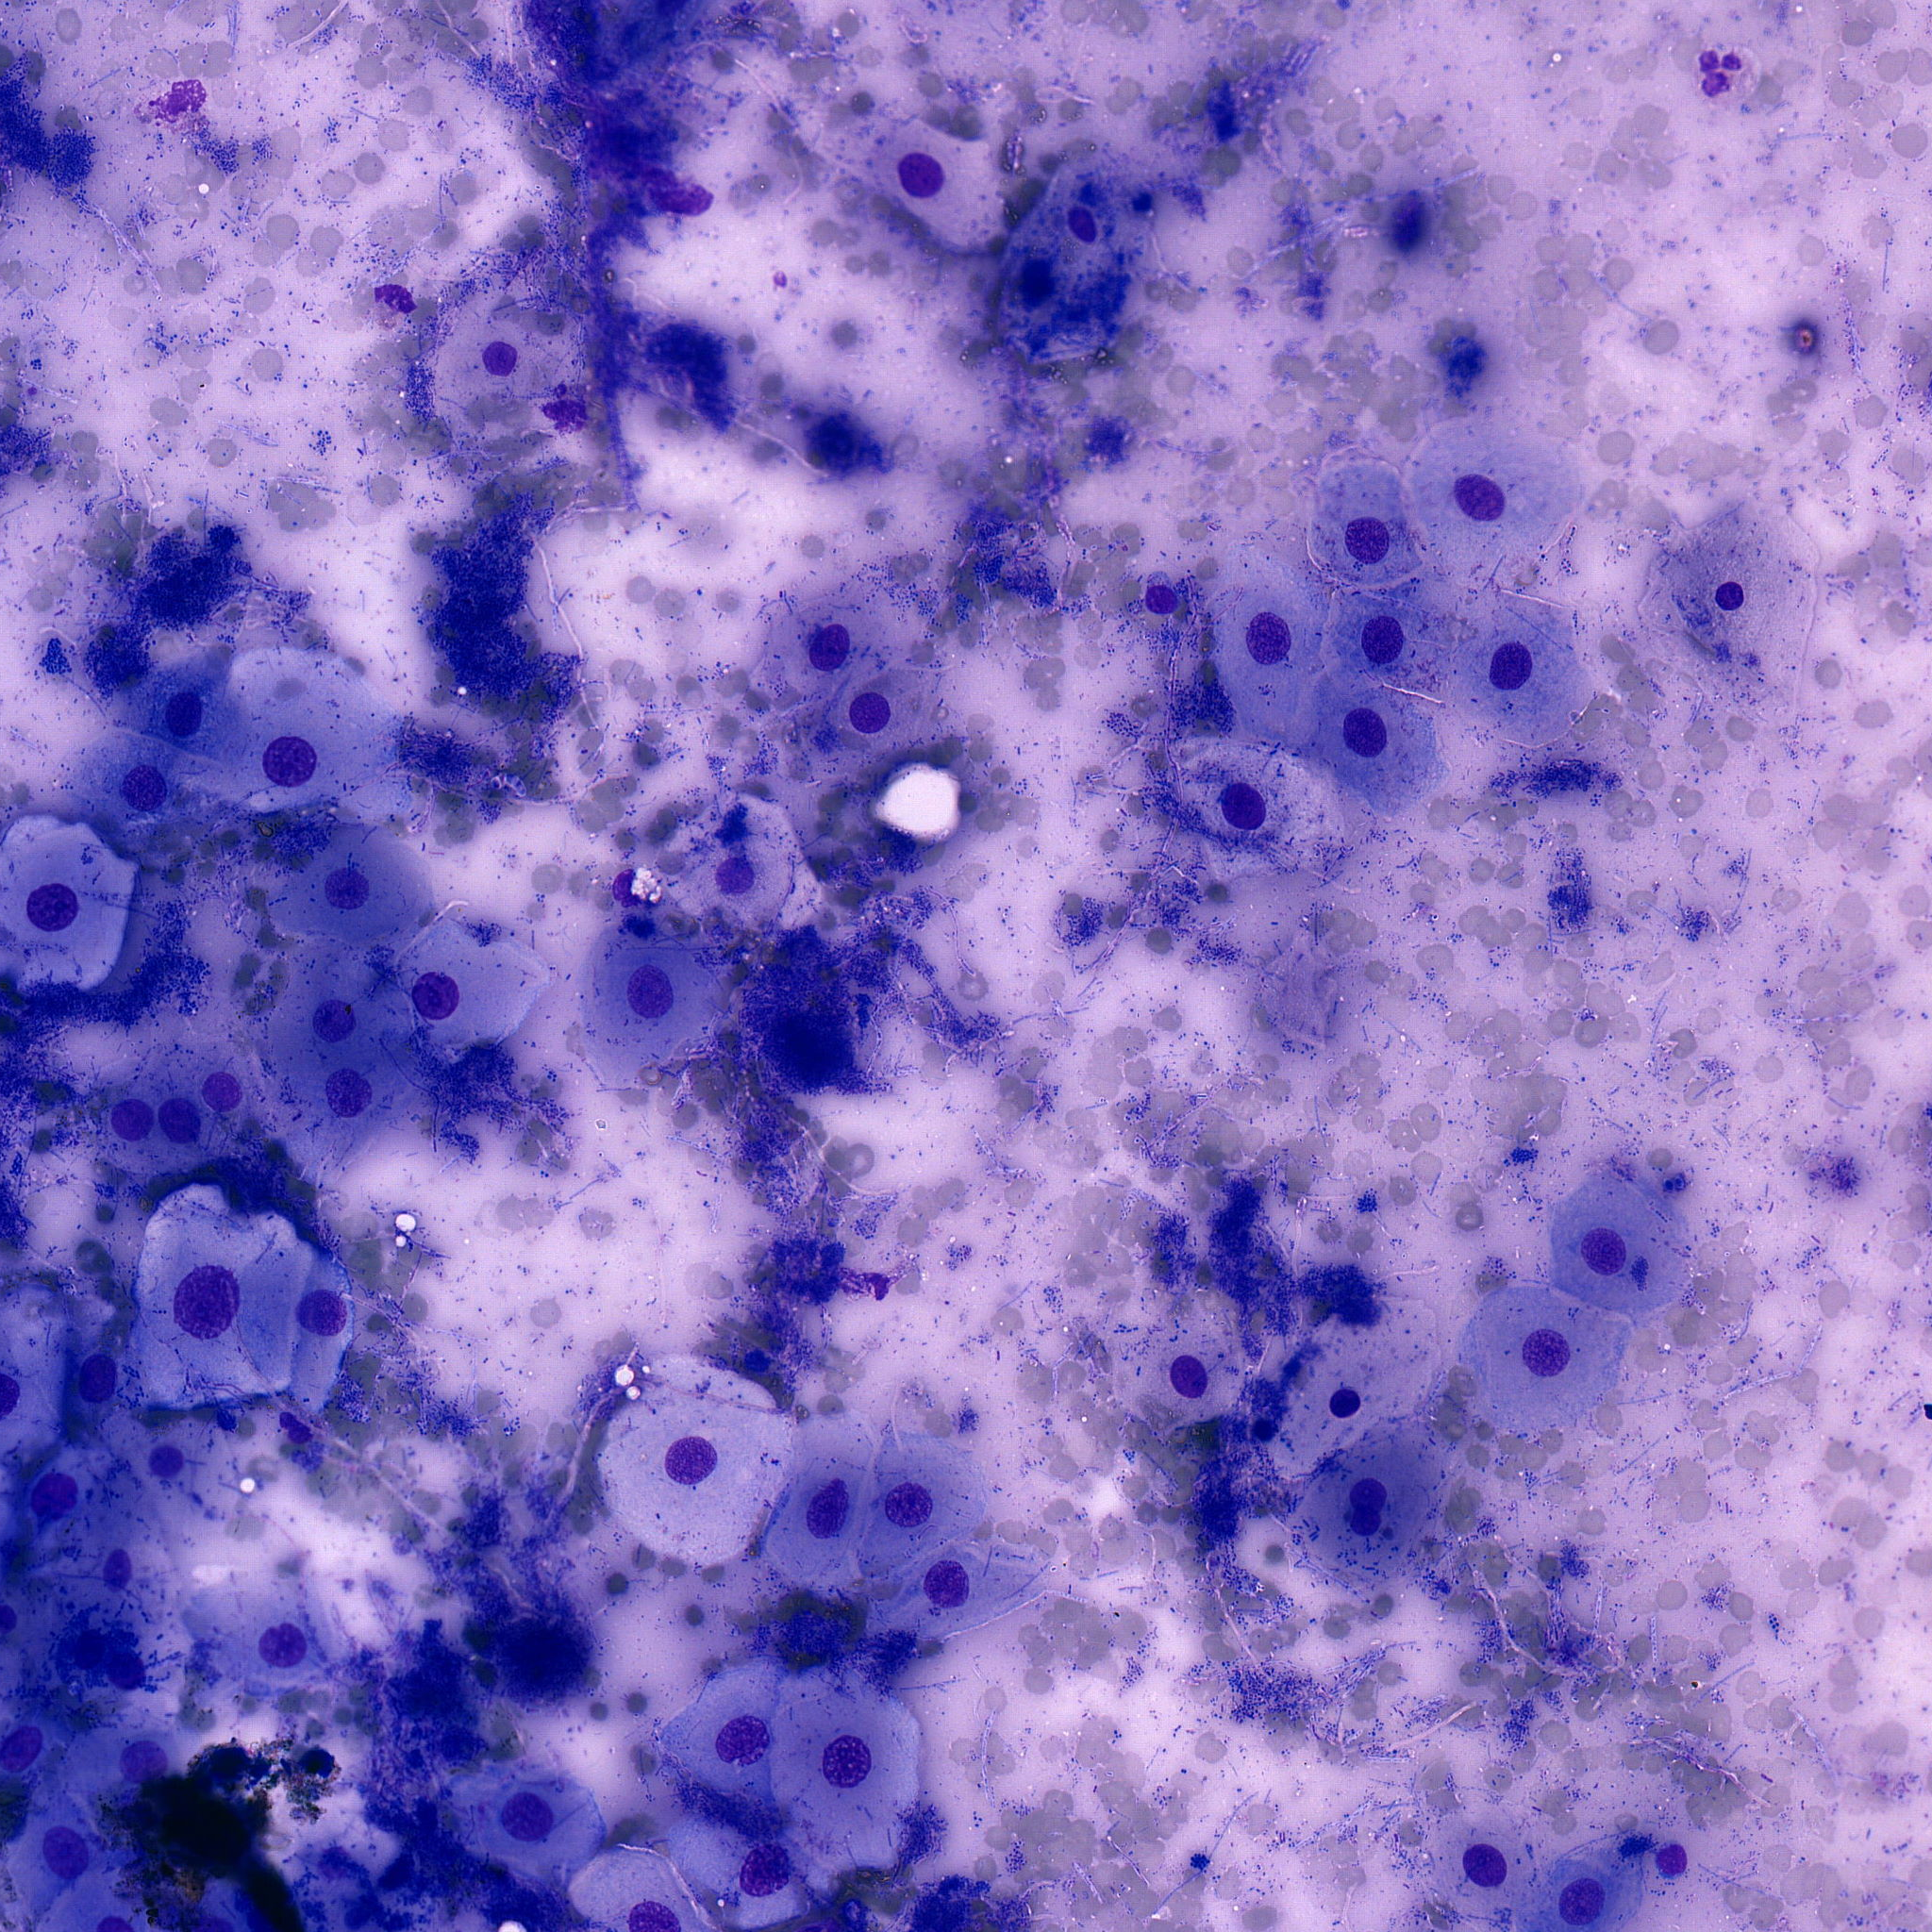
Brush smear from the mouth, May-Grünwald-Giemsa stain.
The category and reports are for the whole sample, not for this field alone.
Sample category I (scale I to IV): normal or benign squamous epithelial cells, no cytological atypia.
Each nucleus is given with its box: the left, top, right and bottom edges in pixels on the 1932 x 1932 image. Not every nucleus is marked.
Nuclei: left=901, top=155, right=942, bottom=195; left=1066, top=206, right=1096, bottom=241; left=1018, top=258, right=1053, bottom=306; left=484, top=340, right=515, bottom=375; left=1452, top=475, right=1505, bottom=521; left=1343, top=517, right=1389, bottom=563; left=1142, top=575, right=1176, bottom=614; left=1716, top=581, right=1744, bottom=608; left=1244, top=610, right=1290, bottom=664; left=1359, top=613, right=1403, bottom=665; left=807, top=623, right=848, bottom=670; left=1488, top=641, right=1532, bottom=691; left=846, top=689, right=890, bottom=734; left=164, top=694, right=199, bottom=735; left=1341, top=707, right=1386, bottom=755; left=260, top=734, right=315, bottom=787; left=125, top=767, right=169, bottom=808; left=1218, top=781, right=1265, bottom=830; left=713, top=855, right=753, bottom=893; left=323, top=862, right=368, bottom=910; left=25, top=881, right=75, bottom=929; left=625, top=965, right=672, bottom=1016; left=410, top=971, right=458, bottom=1021; left=311, top=998, right=353, bottom=1041; left=325, top=1068, right=371, bottom=1116; left=205, top=1073, right=241, bottom=1113; left=114, top=1103, right=152, bottom=1139; left=160, top=1100, right=199, bottom=1141; left=1579, top=1226, right=1625, bottom=1274; left=173, top=1263, right=238, bottom=1338; left=296, top=1290, right=347, bottom=1335; left=1521, top=1328, right=1569, bottom=1376; left=1168, top=1354, right=1207, bottom=1398; left=79, top=1357, right=114, bottom=1400; left=0, top=1376, right=19, bottom=1414; left=1328, top=1387, right=1360, bottom=1417; left=663, top=1435, right=716, bottom=1485; left=149, top=1447, right=183, bottom=1475; left=31, top=1475, right=78, bottom=1511; left=1351, top=1480, right=1387, bottom=1513; left=883, top=1480, right=932, bottom=1526; left=805, top=1478, right=848, bottom=1538; left=1352, top=1512, right=1380, bottom=1535; left=104, top=1550, right=130, bottom=1590; left=922, top=1558, right=968, bottom=1607; left=260, top=1625, right=306, bottom=1670; left=714, top=1714, right=769, bottom=1764; left=3, top=1726, right=43, bottom=1769; left=821, top=1734, right=871, bottom=1787; left=123, top=1743, right=165, bottom=1780; left=499, top=1791, right=553, bottom=1840; left=42, top=1825, right=88, bottom=1879; left=739, top=1841, right=791, bottom=1896; left=1558, top=1877, right=1605, bottom=1924; left=626, top=1900, right=679, bottom=1931; left=96, top=1914, right=132, bottom=1931
Patient's initial cytology report: Normal.
Review of this slide: NILM (glandular cells).